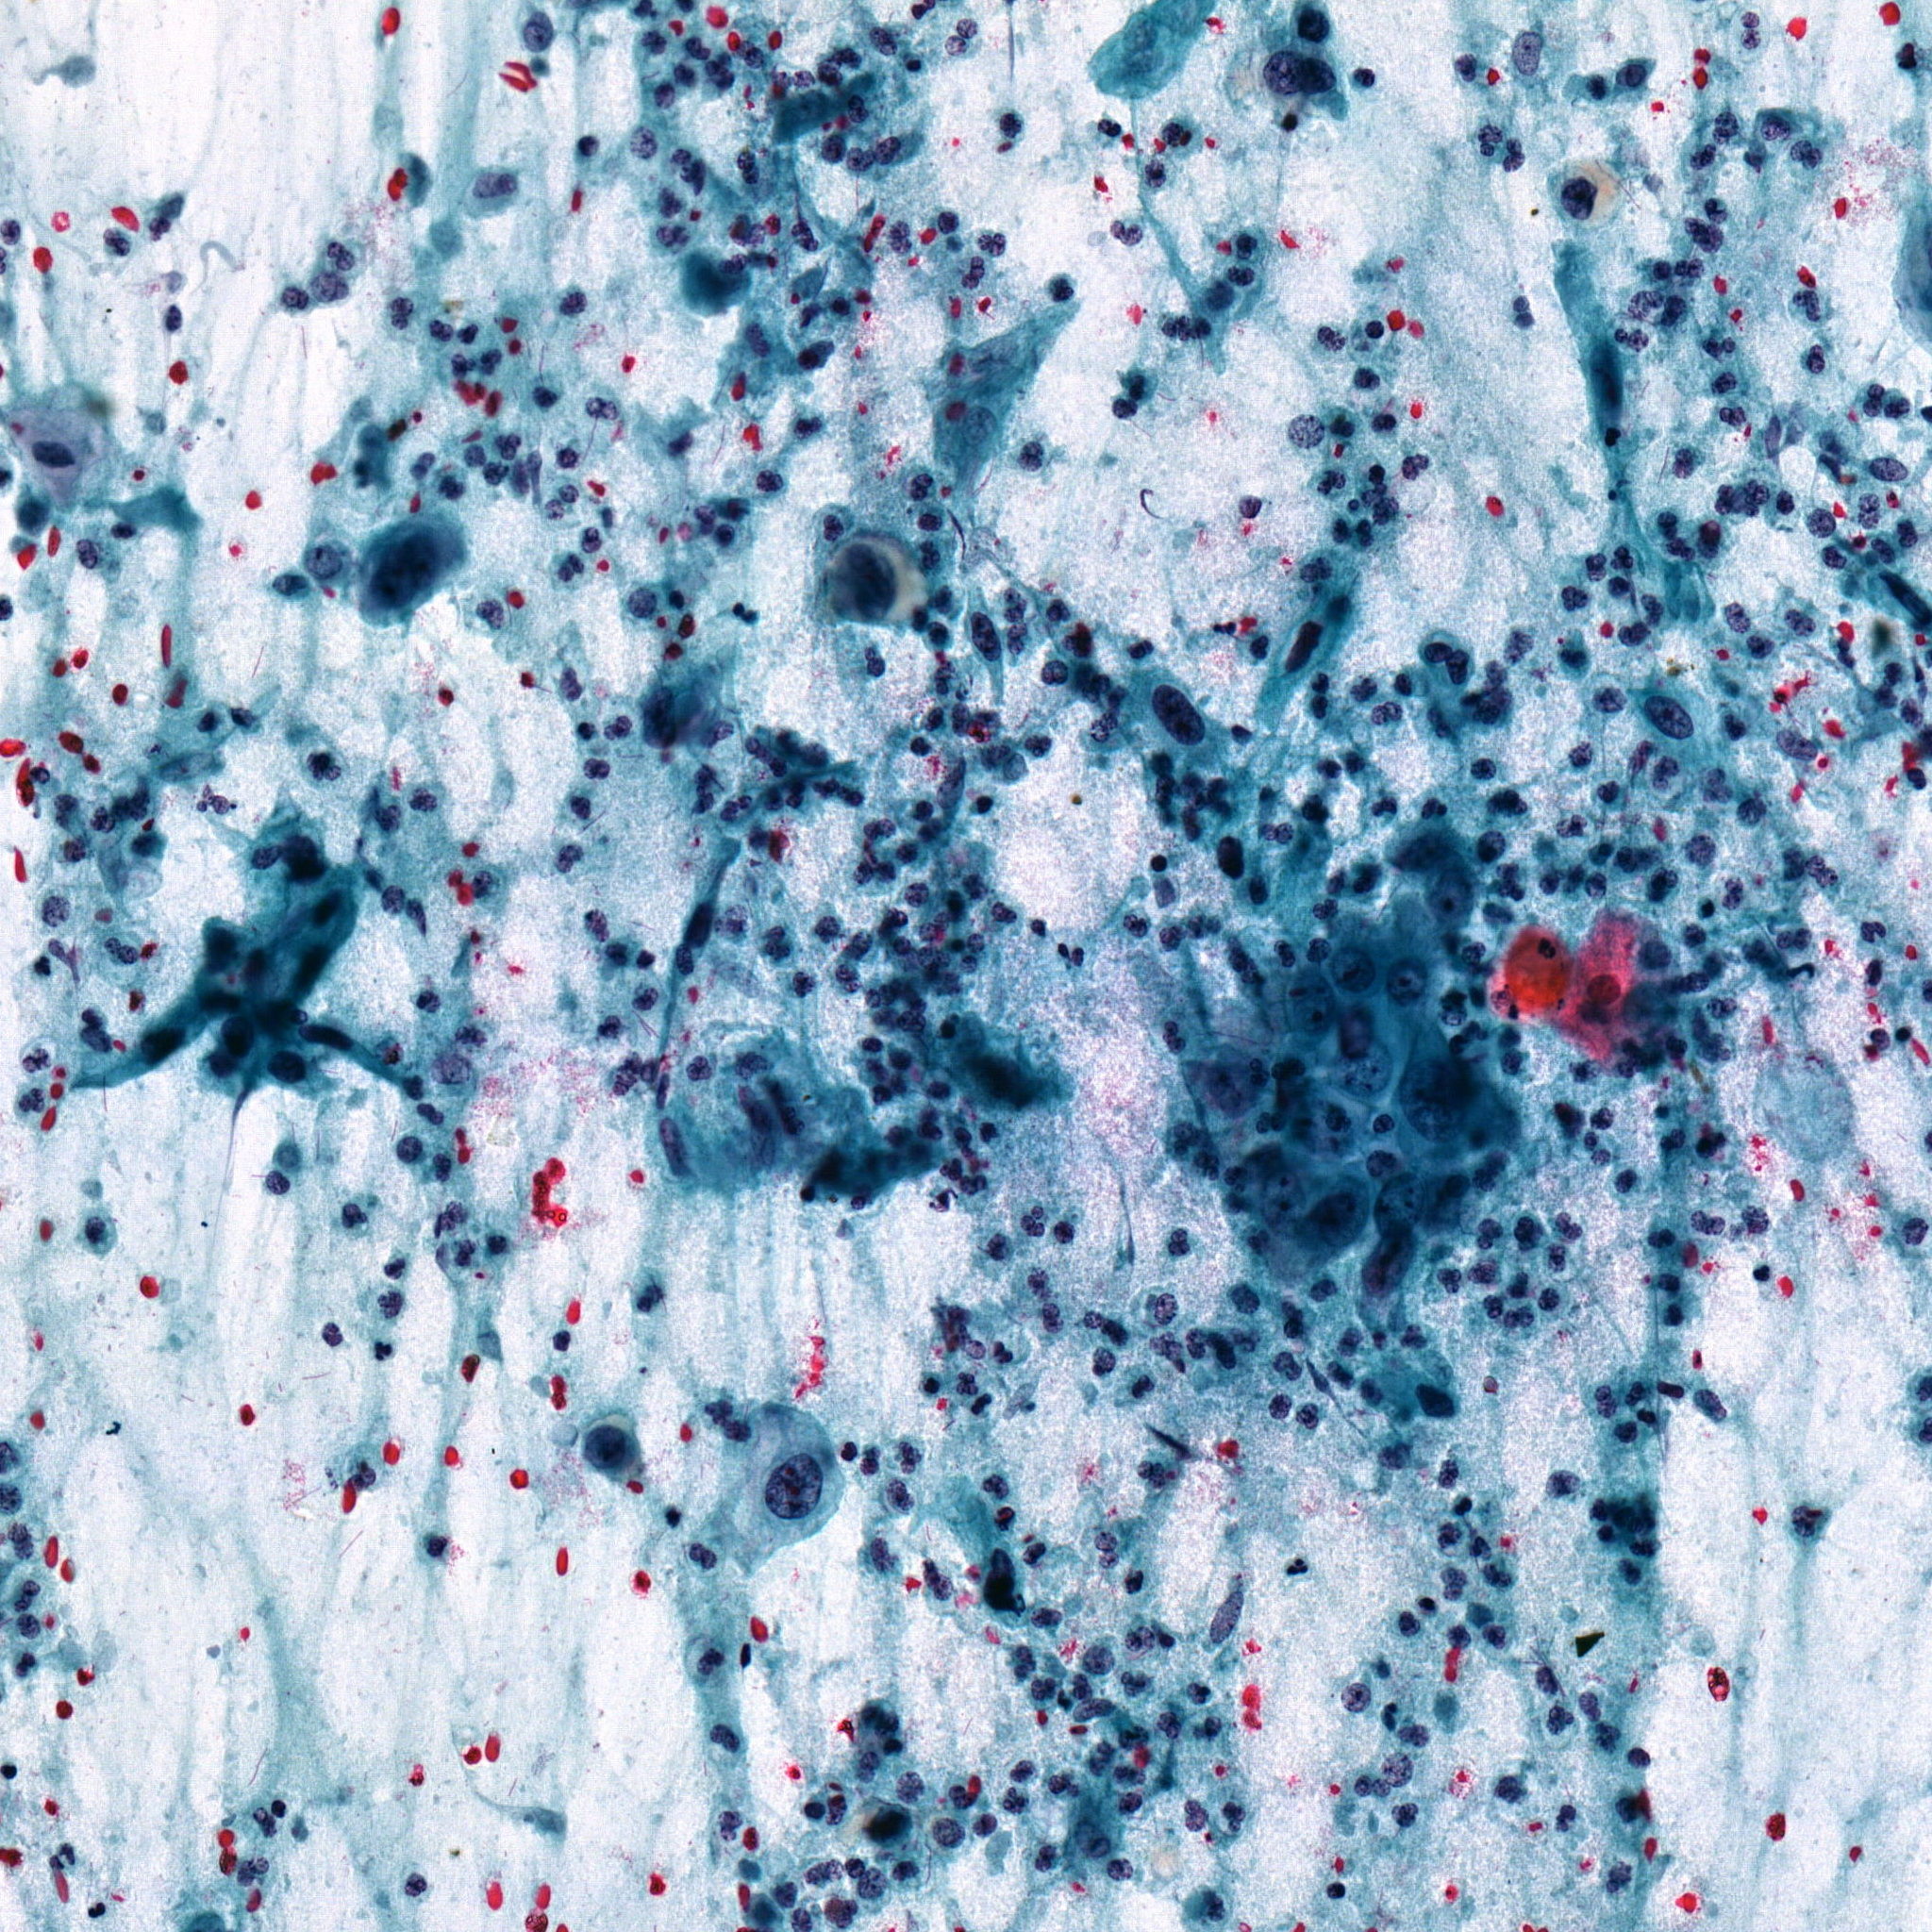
Oral brush cytology, Pap stain.
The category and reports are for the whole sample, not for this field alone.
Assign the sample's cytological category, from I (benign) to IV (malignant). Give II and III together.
Category IV: malignant cells.
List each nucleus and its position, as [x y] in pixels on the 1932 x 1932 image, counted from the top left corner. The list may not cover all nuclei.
Nuclei: [537 31]; [1527 54]; [1285 72]; [1579 197]; [54 454]; [1304 646]; [1178 714]; [1667 716]; [1307 1007]; [1360 1067]; [1284 1203]; [1399 1206]; [1387 1266]; [1435 1399]; [609 1448]; [793 1487]; [1000 1580]
Original report on the patient: Squamous cell carcinoma.
Later read of this slide: Bizarre cells, multinucleation, notched nucleus, eosinophilic prominent nucleoli, tadpole cells are present; SCC.